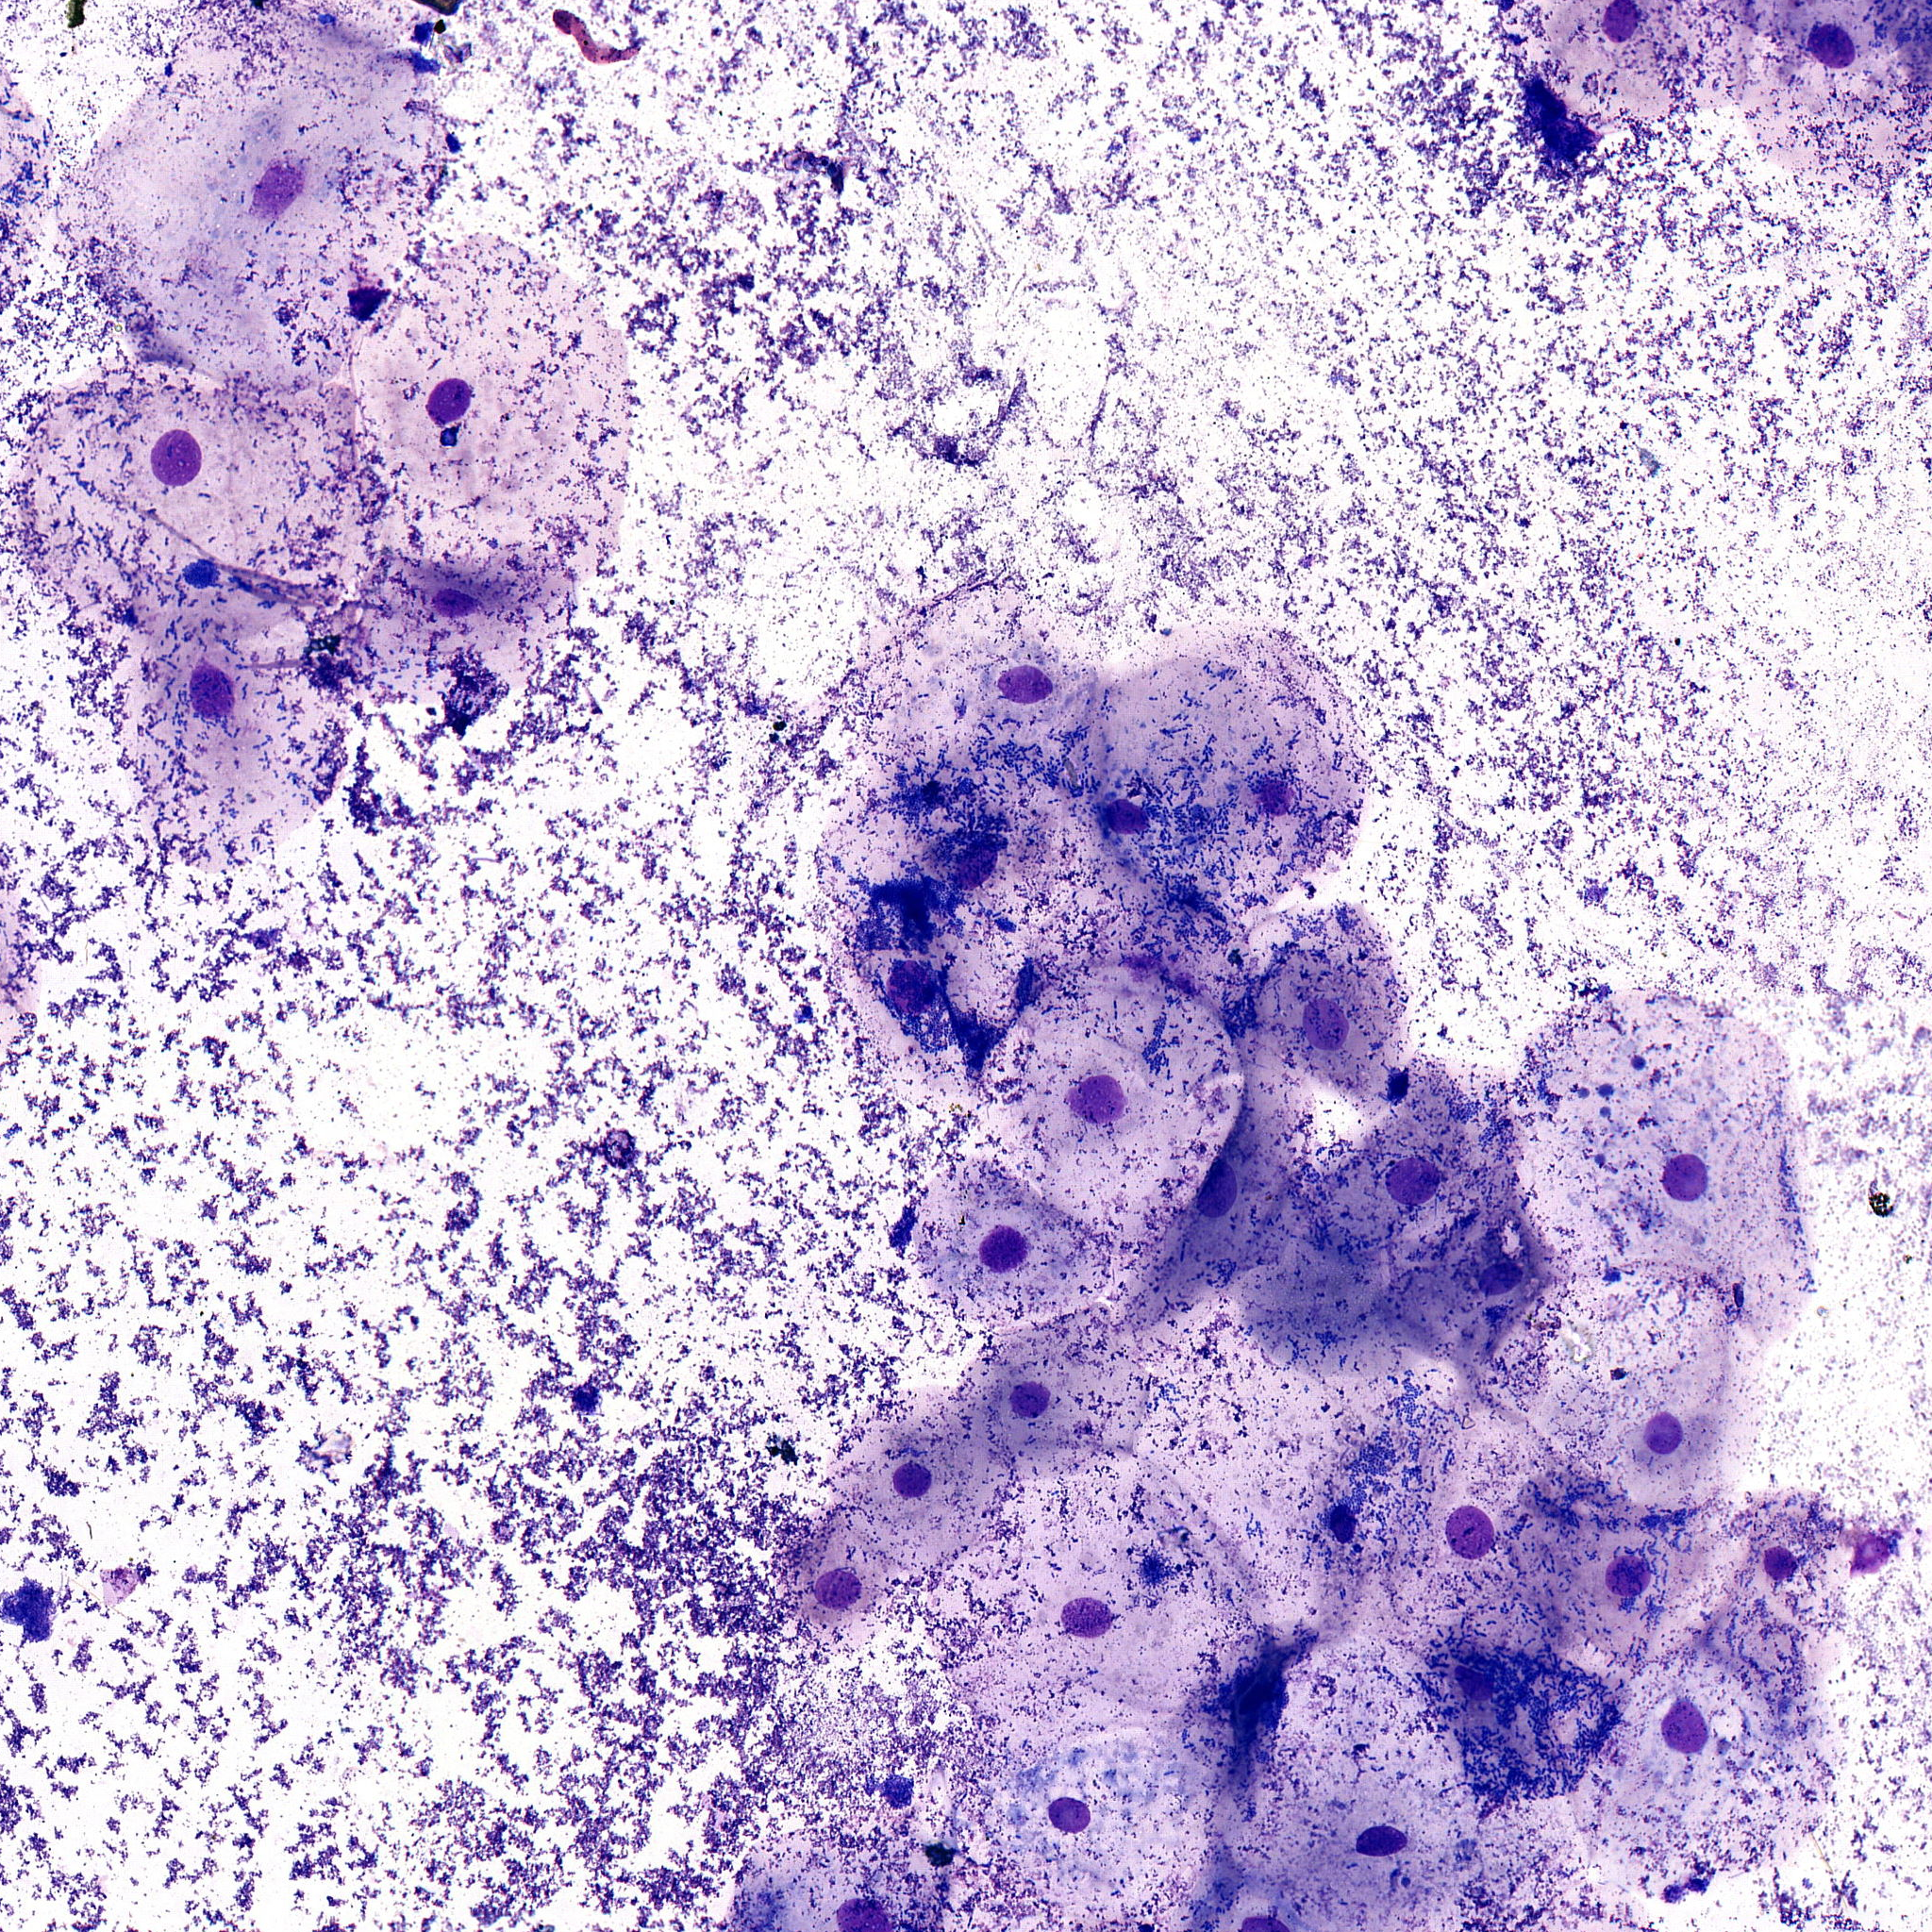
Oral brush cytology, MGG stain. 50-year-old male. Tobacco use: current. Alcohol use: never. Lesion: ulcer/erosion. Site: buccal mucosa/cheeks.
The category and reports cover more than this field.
Cytological category of the sample: I of IV, normal or benign squamous epithelial cells, no cytological atypia.
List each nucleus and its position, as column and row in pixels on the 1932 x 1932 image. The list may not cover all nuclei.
Nuclei: column 1620, row 22; column 1831, row 46; column 277, row 191; column 449, row 402; column 176, row 457; column 456, row 603; column 1025, row 685; column 212, row 689; column 1278, row 798; column 1127, row 817; column 974, row 868; column 1325, row 1024; column 1096, row 1100; column 1684, row 1178; column 1414, row 1181; column 1218, row 1186; column 1005, row 1250; column 1499, row 1278; column 1030, row 1400; column 1662, row 1433; column 912, row 1480; column 1470, row 1532; column 1780, row 1564; column 1628, row 1575; column 838, row 1591; column 1088, row 1617; column 1685, row 1726; column 1069, row 1815; column 1382, row 1841; column 865, row 1915
First report, for the patient: Normal.
Second report, for this slide: NILM.